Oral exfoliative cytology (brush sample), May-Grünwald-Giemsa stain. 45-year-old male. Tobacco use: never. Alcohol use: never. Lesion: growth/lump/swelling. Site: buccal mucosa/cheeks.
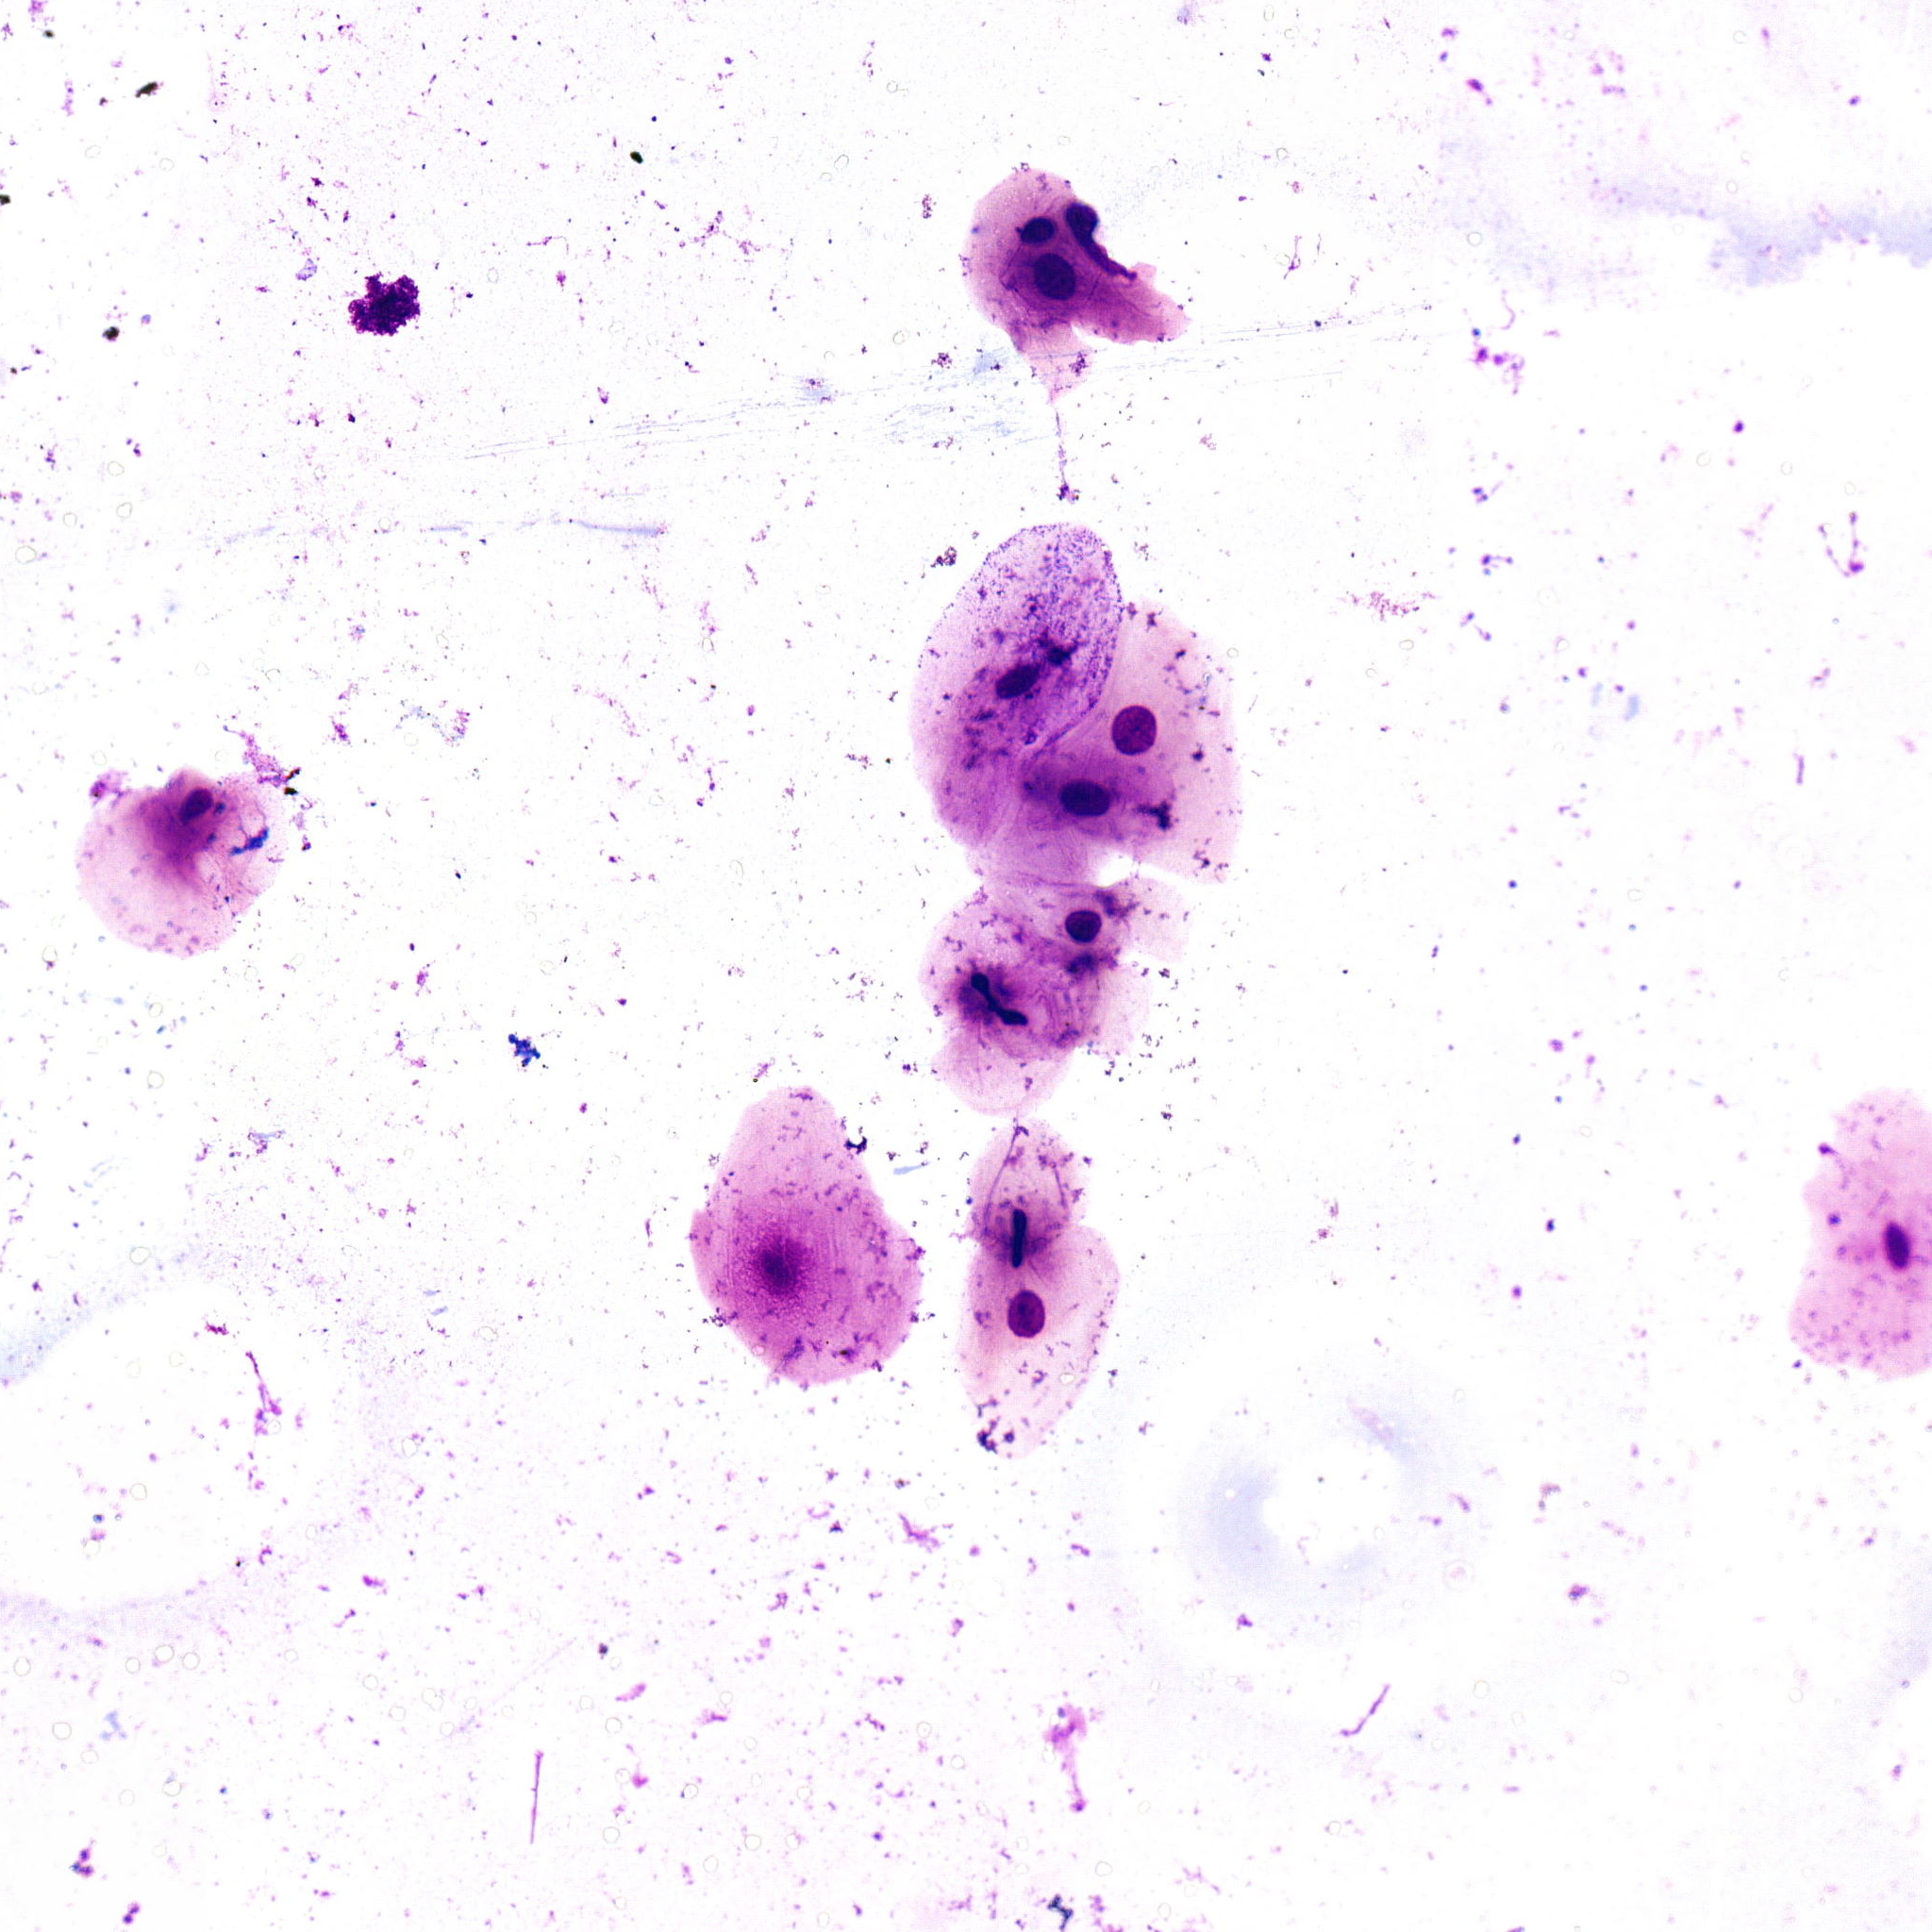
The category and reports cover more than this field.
Cytological category of the sample: I of IV, benign squamous cells without atypia.
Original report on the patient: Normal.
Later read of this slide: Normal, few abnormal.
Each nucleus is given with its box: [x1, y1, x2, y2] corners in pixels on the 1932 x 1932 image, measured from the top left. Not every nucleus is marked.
Nuclei: [1036, 256, 1074, 300]; [994, 662, 1041, 698]; [1111, 706, 1156, 755]; [1059, 778, 1110, 815]; [180, 789, 211, 819]; [1066, 910, 1099, 941]; [1884, 1222, 1912, 1269]; [761, 1250, 788, 1297]; [1008, 1290, 1044, 1337]